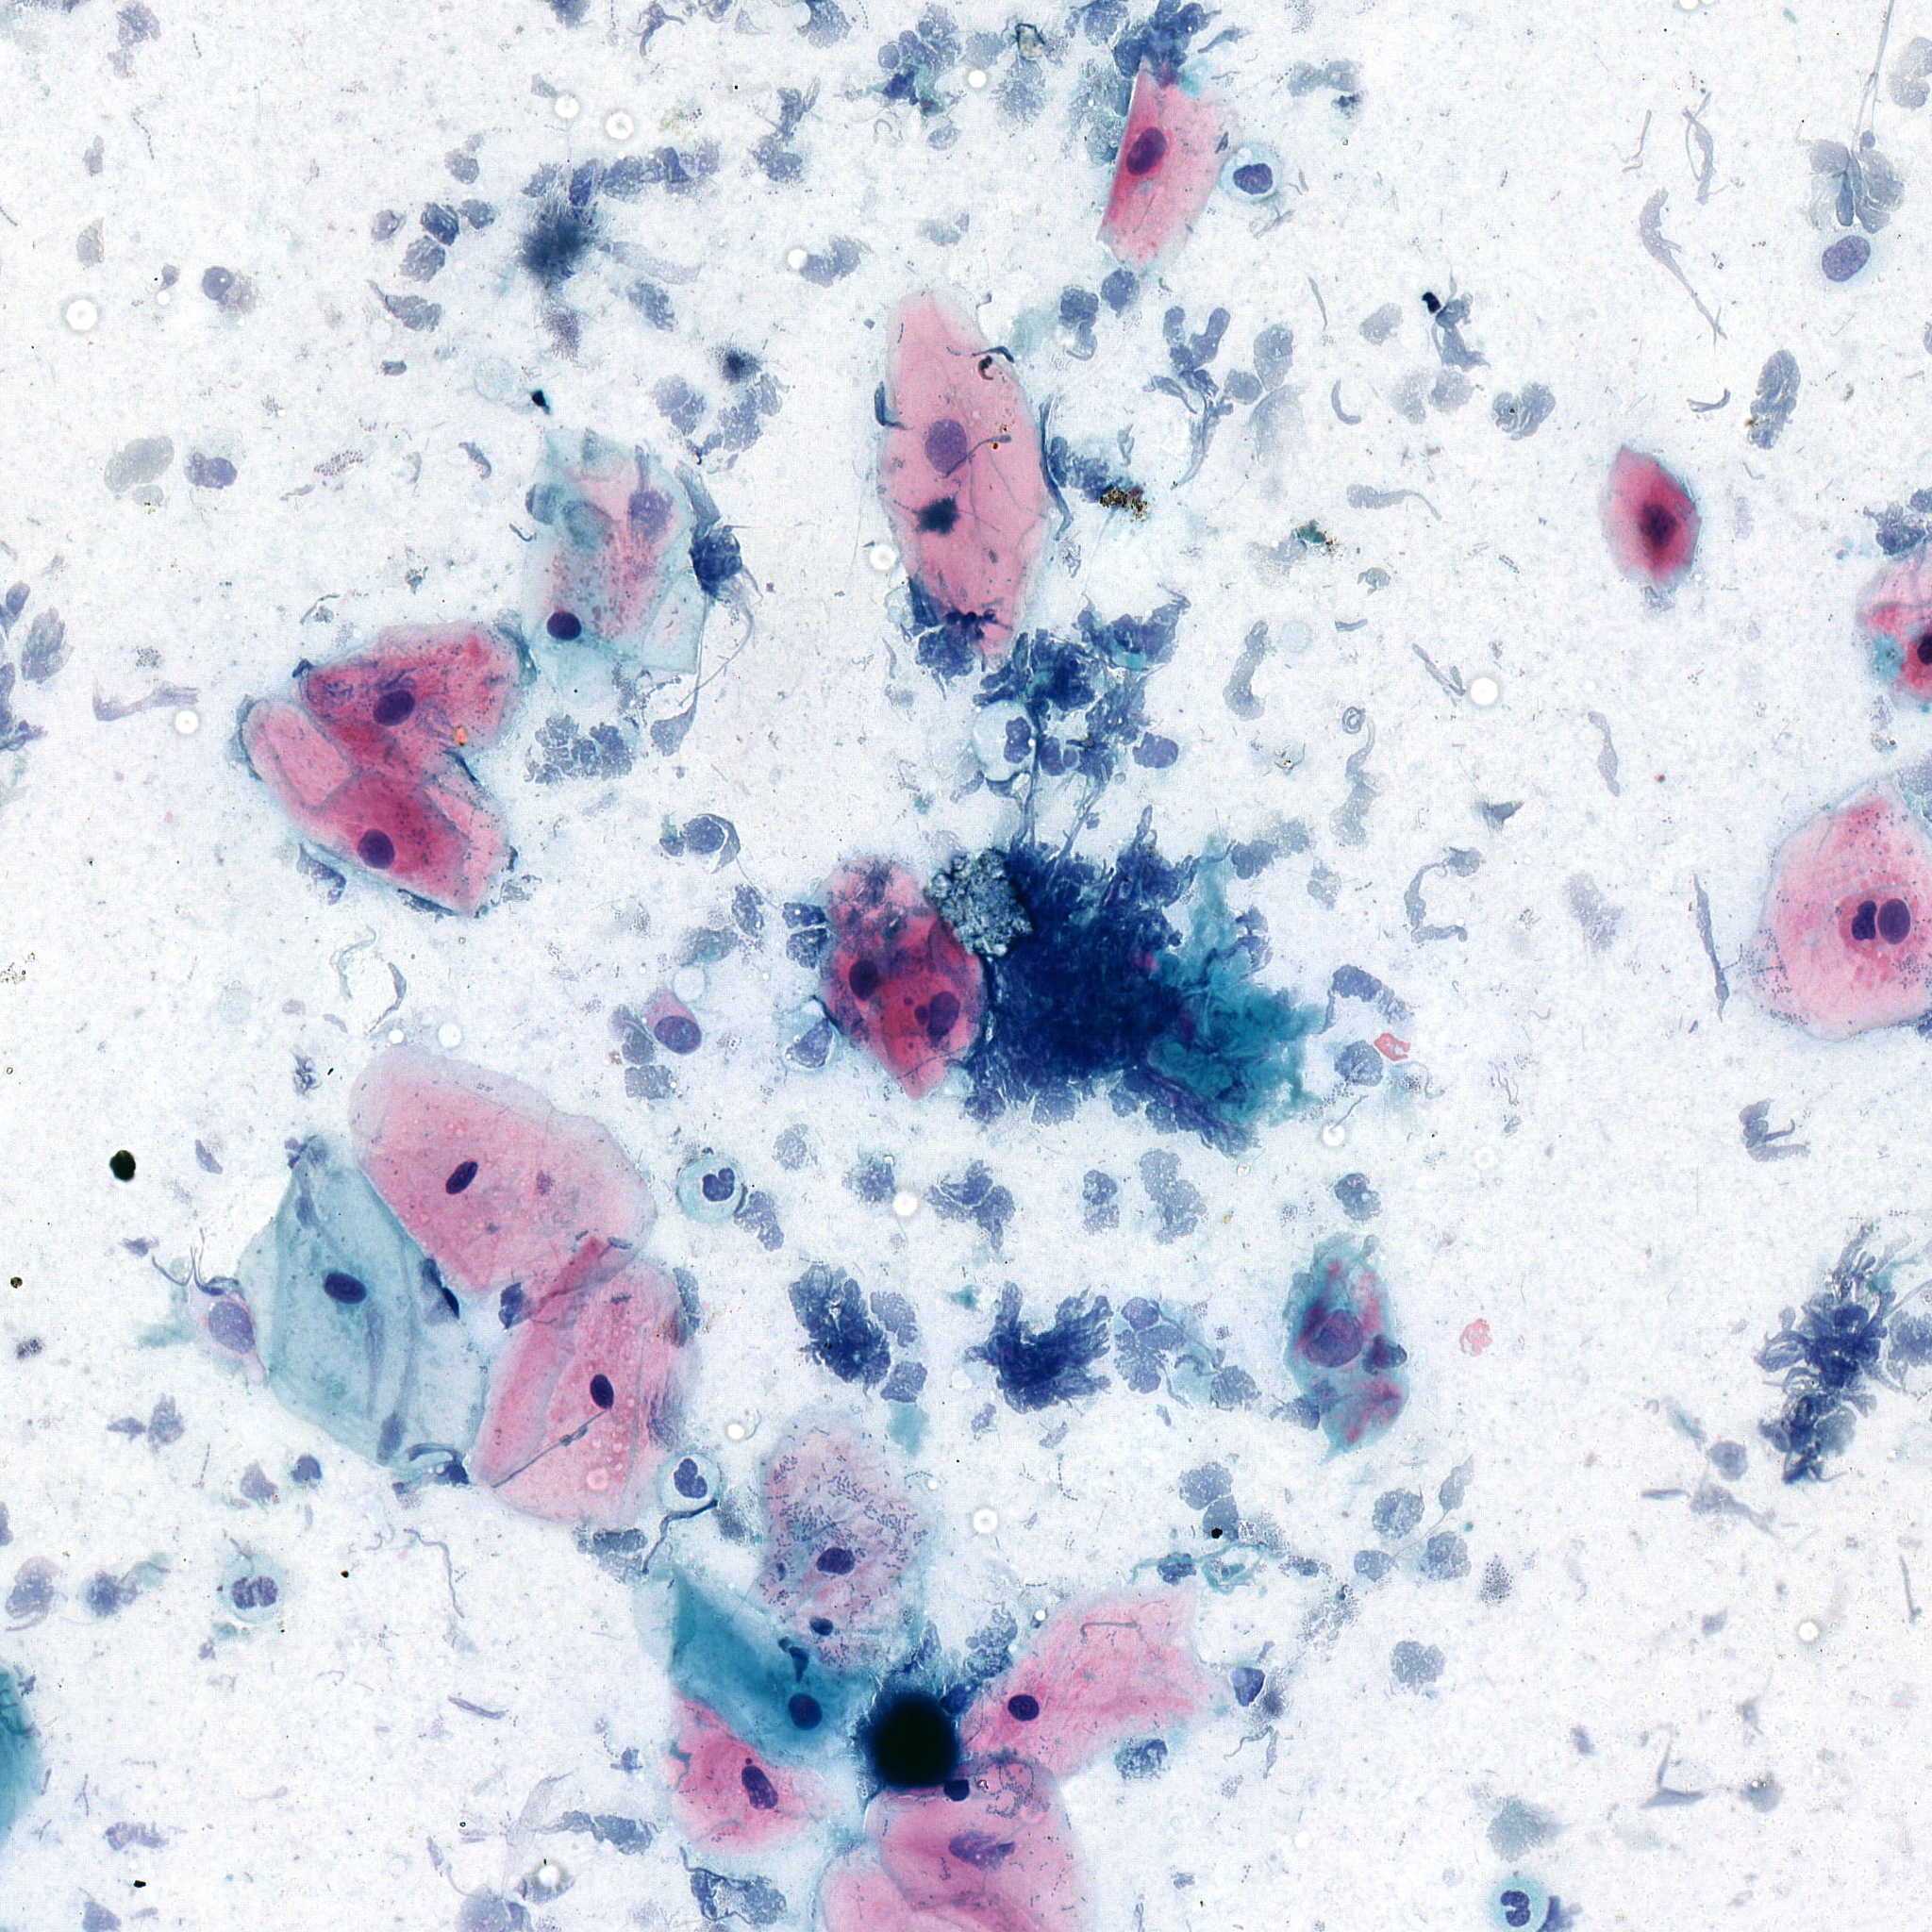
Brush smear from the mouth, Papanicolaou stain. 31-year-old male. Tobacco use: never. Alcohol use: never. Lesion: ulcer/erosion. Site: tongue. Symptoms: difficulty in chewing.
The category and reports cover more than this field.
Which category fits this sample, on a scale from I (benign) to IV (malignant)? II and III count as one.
Category II or III: mild changes up to atypical or suspicious cells, not definitely malignant.
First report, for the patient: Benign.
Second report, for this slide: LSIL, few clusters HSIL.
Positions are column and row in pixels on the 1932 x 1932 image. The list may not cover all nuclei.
Nuclei: column 1146, row 152; column 946, row 447; column 1658, row 526; column 565, row 626; column 395, row 707; column 377, row 849; column 1893, row 921; column 866, row 979; column 943, row 1016; column 462, row 1178; column 345, row 1288; column 602, row 1391; column 835, row 1561; column 1023, row 1707; column 805, row 1711; column 759, row 1786; column 957, row 1790